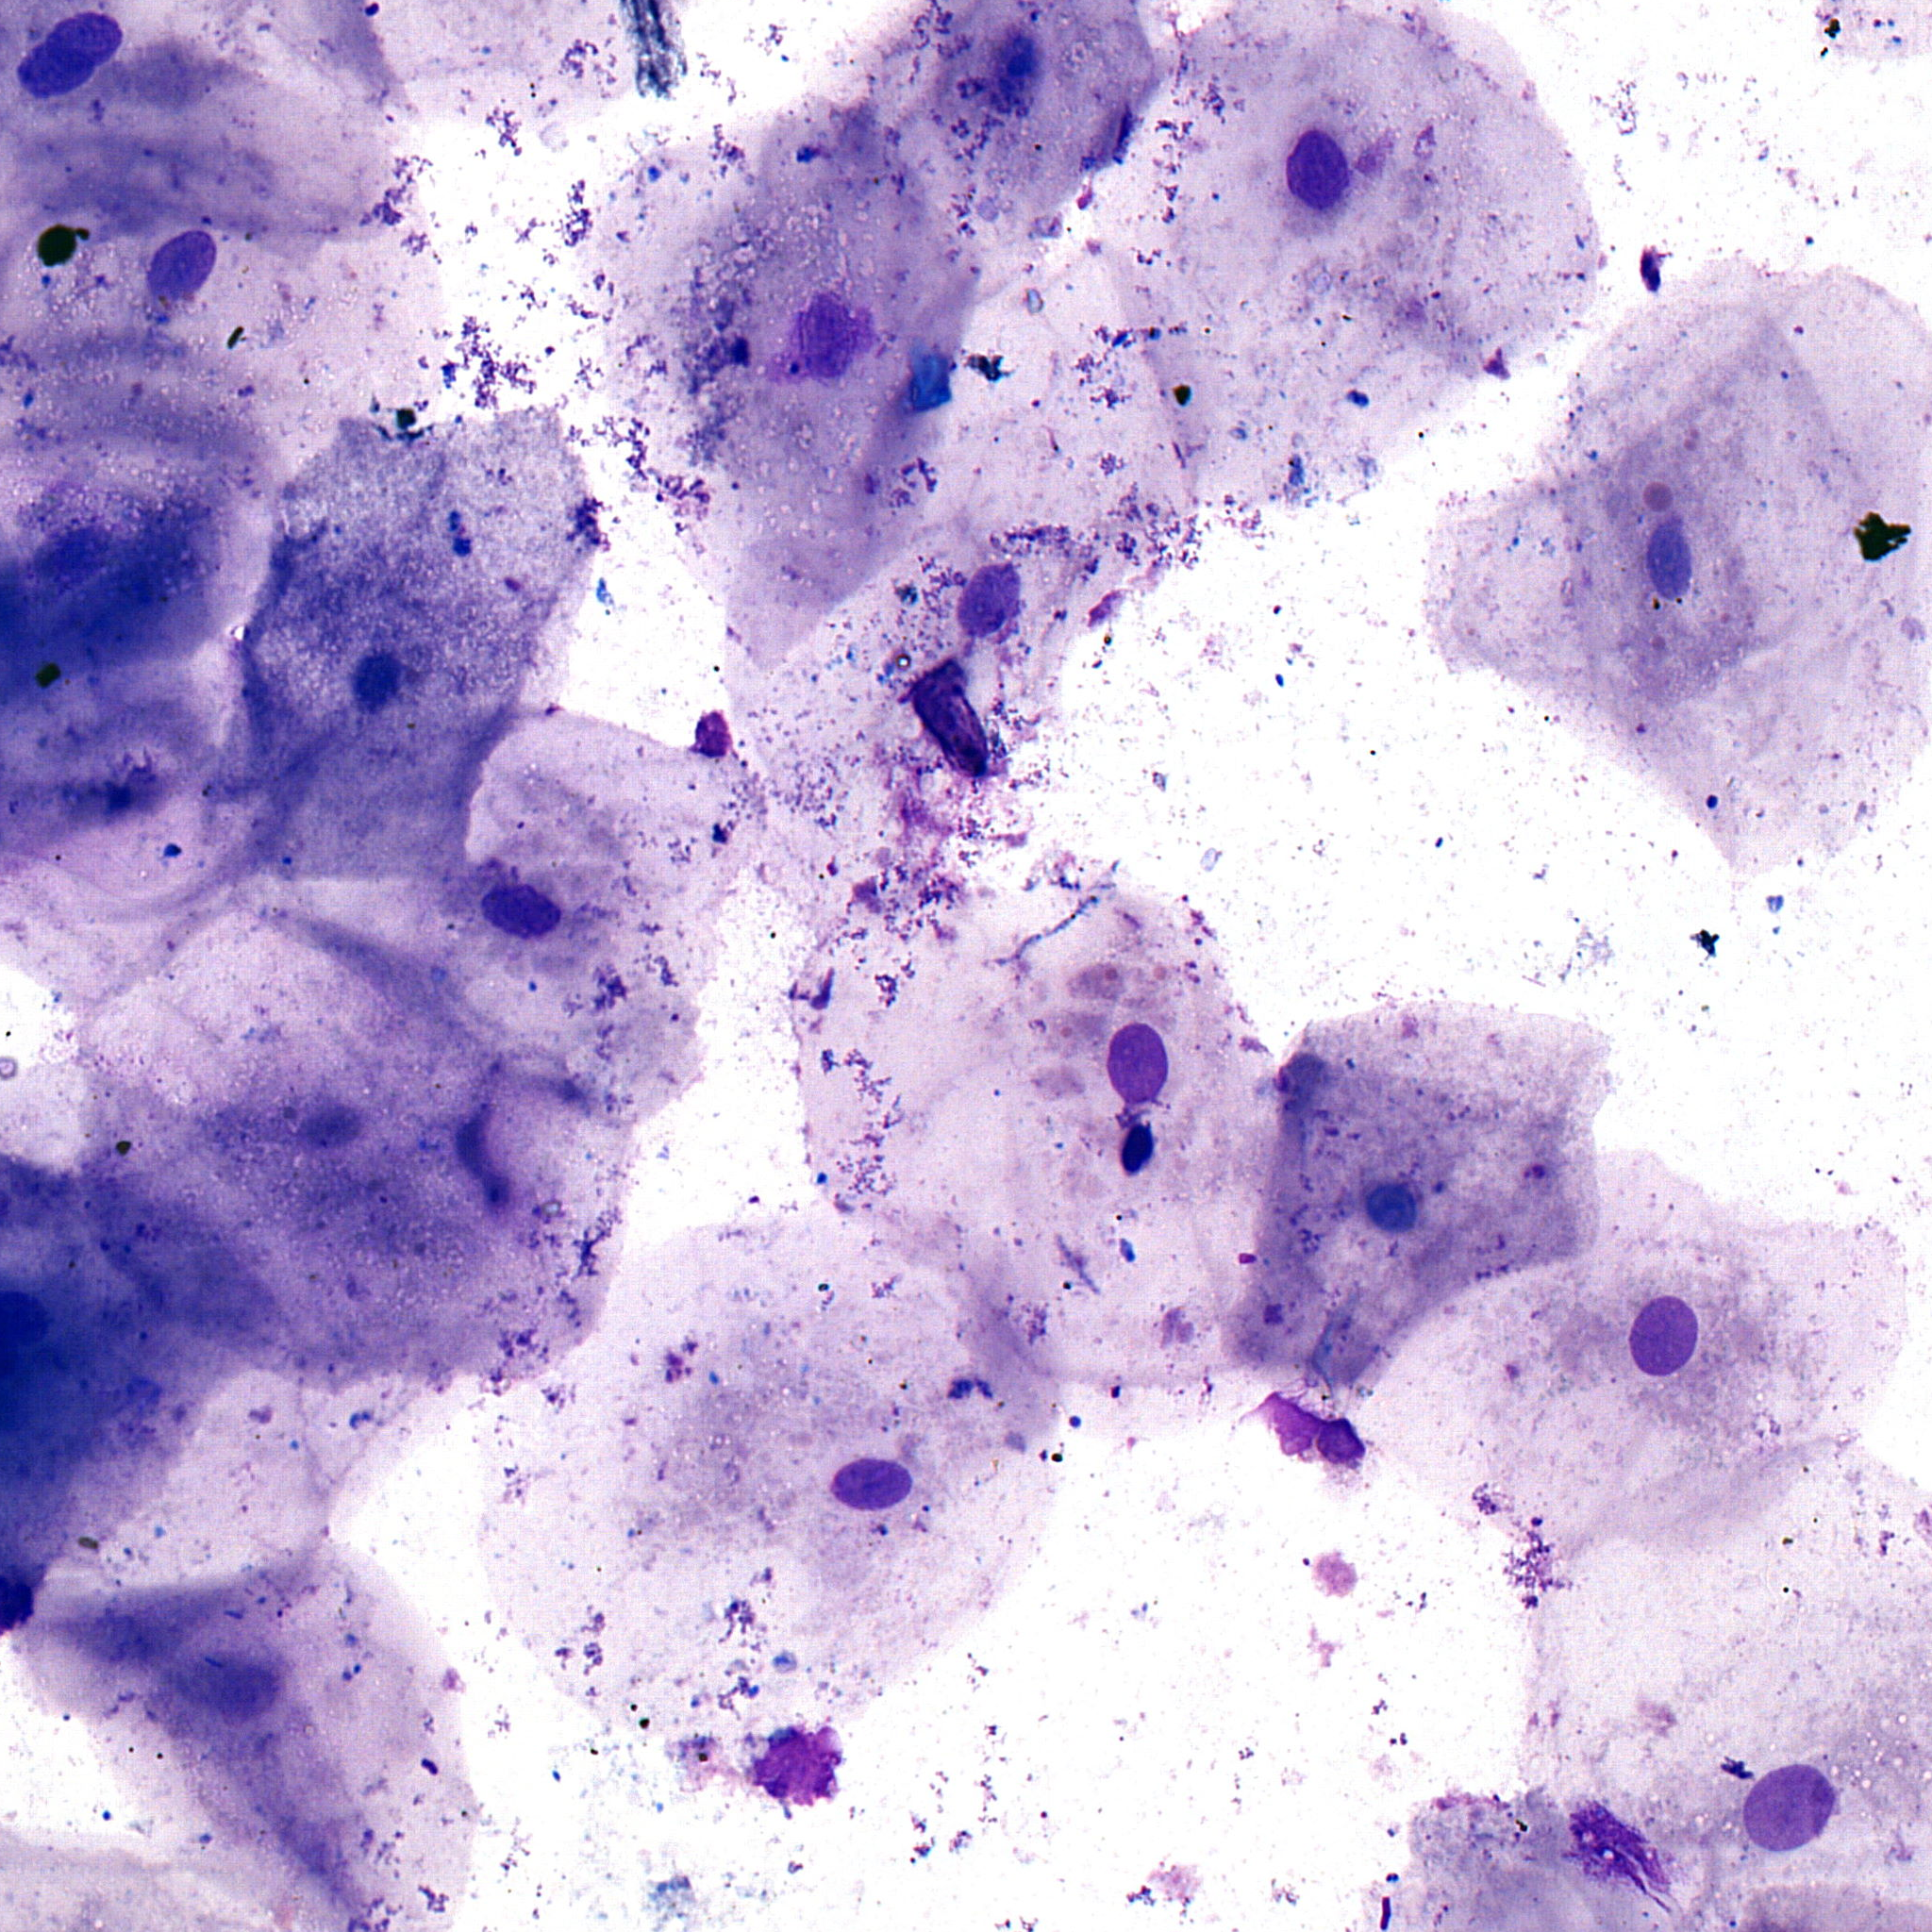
Cells brushed from the oral mucosa, May-Grünwald-Giemsa stain.
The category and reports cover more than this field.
Cytological category of the sample: I of IV, normal or benign squamous epithelial cells, no cytological atypia.
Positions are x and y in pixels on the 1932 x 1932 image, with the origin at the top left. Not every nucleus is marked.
Nuclei: x=86, y=41; x=54, y=69; x=1317, y=169; x=183, y=264; x=829, y=335; x=1670, y=559; x=989, y=599; x=378, y=680; x=521, y=910; x=1137, y=1068; x=330, y=1128; x=1392, y=1207; x=25, y=1317; x=1664, y=1335; x=871, y=1483; x=1790, y=1807
First report, for the patient: Normal.
Second report, for this slide: NILM.